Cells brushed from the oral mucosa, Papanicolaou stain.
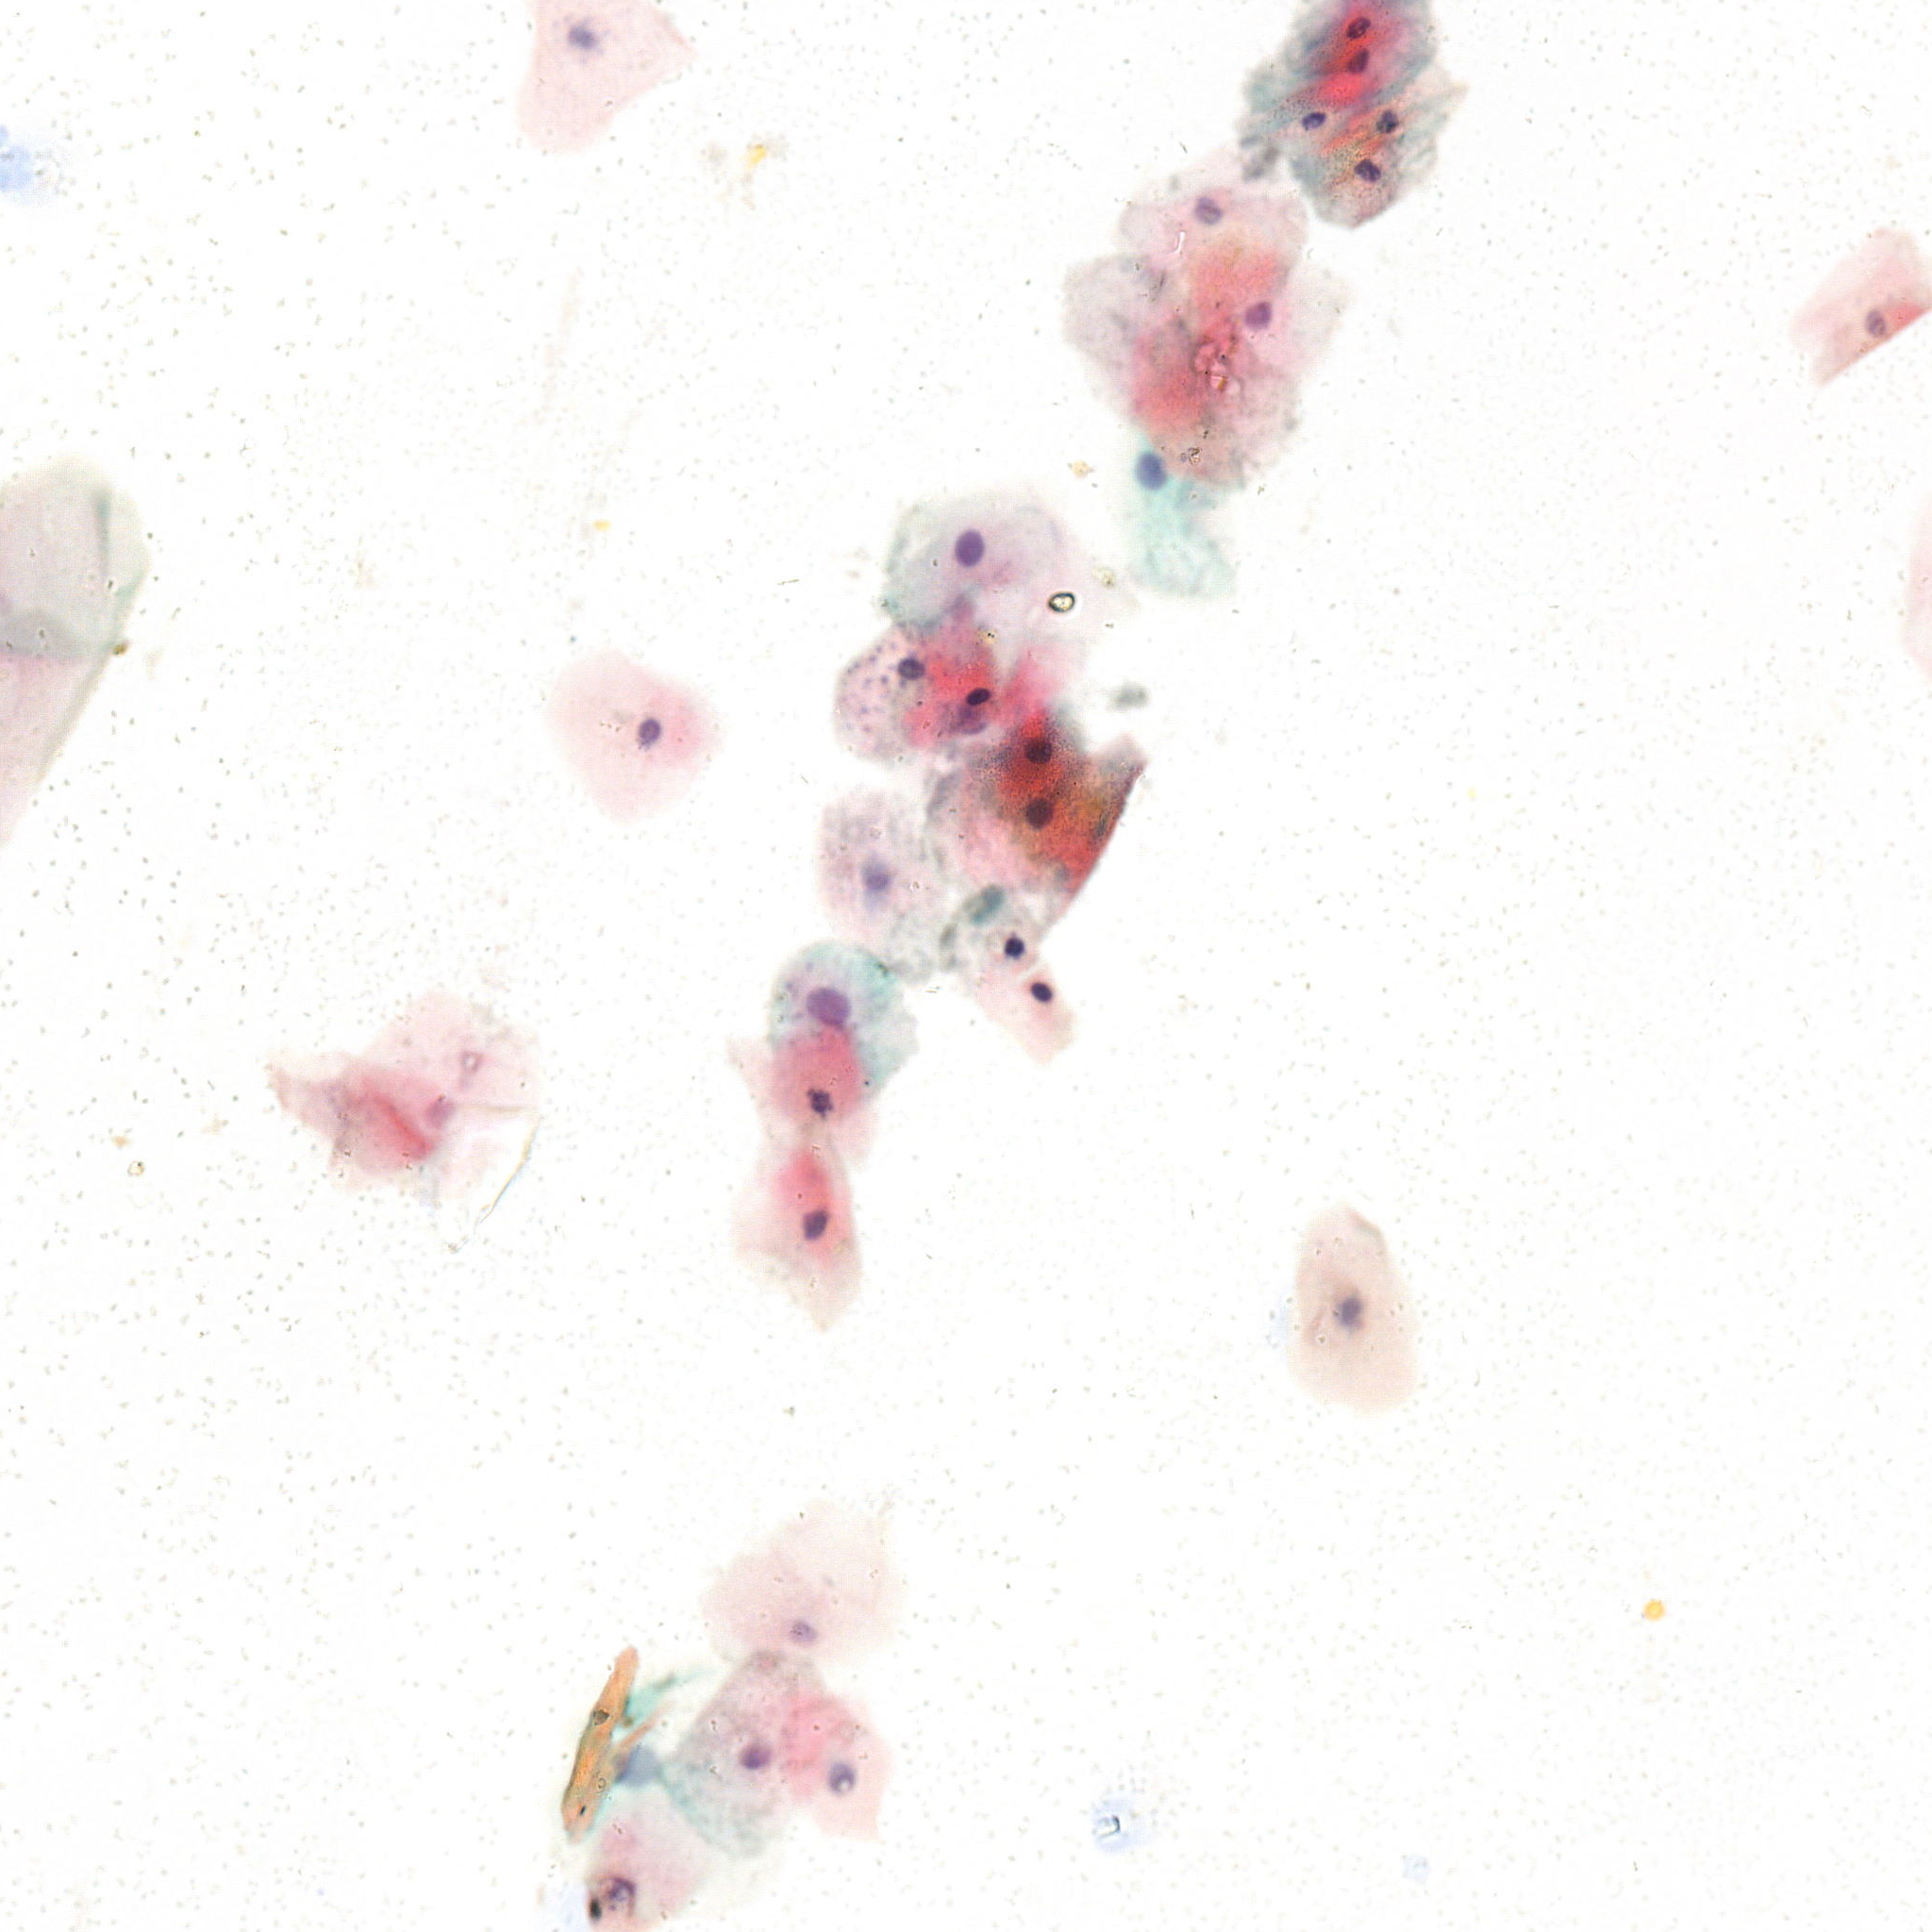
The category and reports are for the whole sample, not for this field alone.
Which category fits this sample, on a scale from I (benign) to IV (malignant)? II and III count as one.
Category I: benign squamous cells without atypia.
Original report on the patient: Absence of atypical or abnormal cells.
Later read of this slide: Normal.
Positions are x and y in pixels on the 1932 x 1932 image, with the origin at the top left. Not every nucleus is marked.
Nuclei: x=1359, y=29; x=582, y=38; x=1359, y=61; x=1314, y=122; x=1387, y=122; x=1368, y=171; x=1208, y=210; x=1261, y=316; x=1875, y=324; x=1151, y=471; x=971, y=549; x=912, y=670; x=979, y=696; x=650, y=735; x=1039, y=753; x=1040, y=812; x=1016, y=947; x=1041, y=992; x=828, y=1006; x=821, y=1102; x=816, y=1226; x=1352, y=1309; x=757, y=1757; x=841, y=1777